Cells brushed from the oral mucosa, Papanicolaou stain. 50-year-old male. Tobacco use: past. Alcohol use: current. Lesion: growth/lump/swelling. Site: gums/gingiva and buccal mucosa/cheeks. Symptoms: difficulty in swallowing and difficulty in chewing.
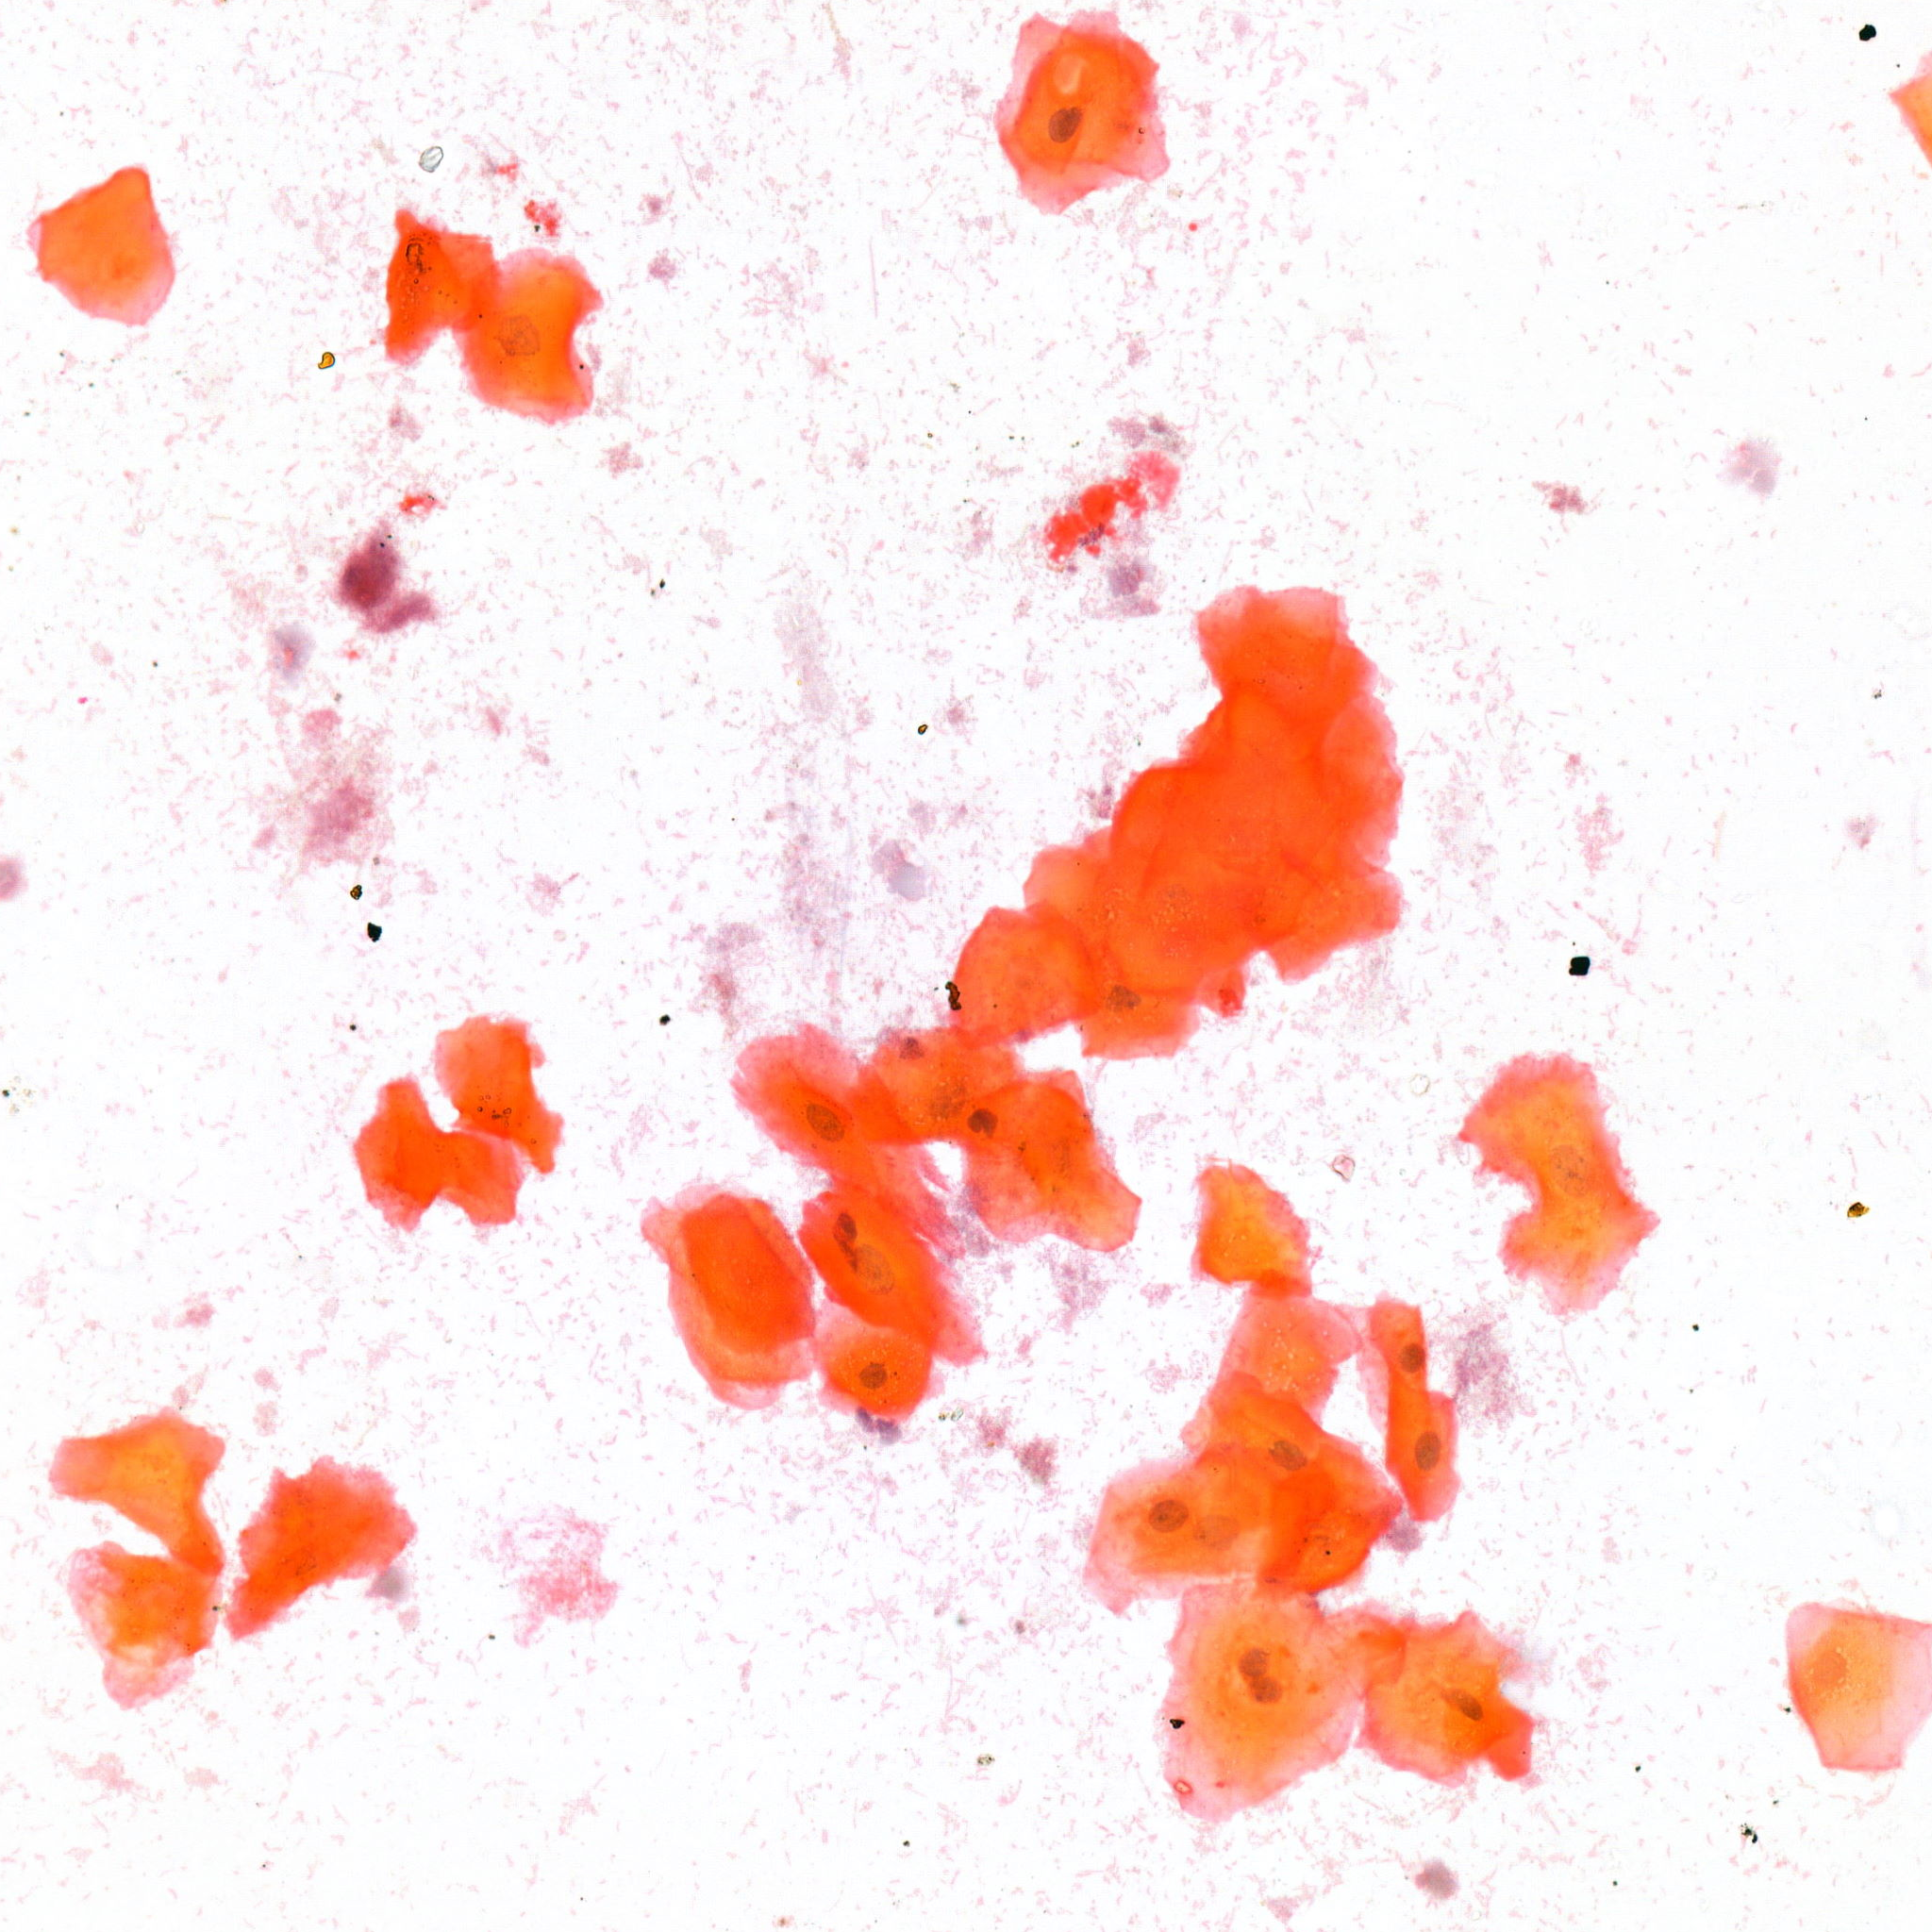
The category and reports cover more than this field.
Sample category I (scale I to IV): benign squamous cells without atypia.
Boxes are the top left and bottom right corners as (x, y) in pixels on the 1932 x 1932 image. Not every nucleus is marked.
Nuclei: (1048, 106), (1081, 143); (1106, 986), (1141, 1009); (806, 1105), (843, 1141); (968, 1110), (998, 1136); (1551, 1146), (1595, 1196); (835, 1214), (856, 1255); (855, 1246), (892, 1292); (1402, 1345), (1424, 1370); (858, 1361), (890, 1391); (1415, 1431), (1440, 1470); (1268, 1440), (1305, 1470); (1149, 1500), (1189, 1533); (1239, 1648), (1267, 1681); (1812, 1652), (1846, 1691); (1252, 1679), (1281, 1703); (1447, 1690), (1483, 1721)
Original report on the patient: Focal dense lymphocytic infiltrate with fibrosis.
Later read of this slide: Normal, cluster.